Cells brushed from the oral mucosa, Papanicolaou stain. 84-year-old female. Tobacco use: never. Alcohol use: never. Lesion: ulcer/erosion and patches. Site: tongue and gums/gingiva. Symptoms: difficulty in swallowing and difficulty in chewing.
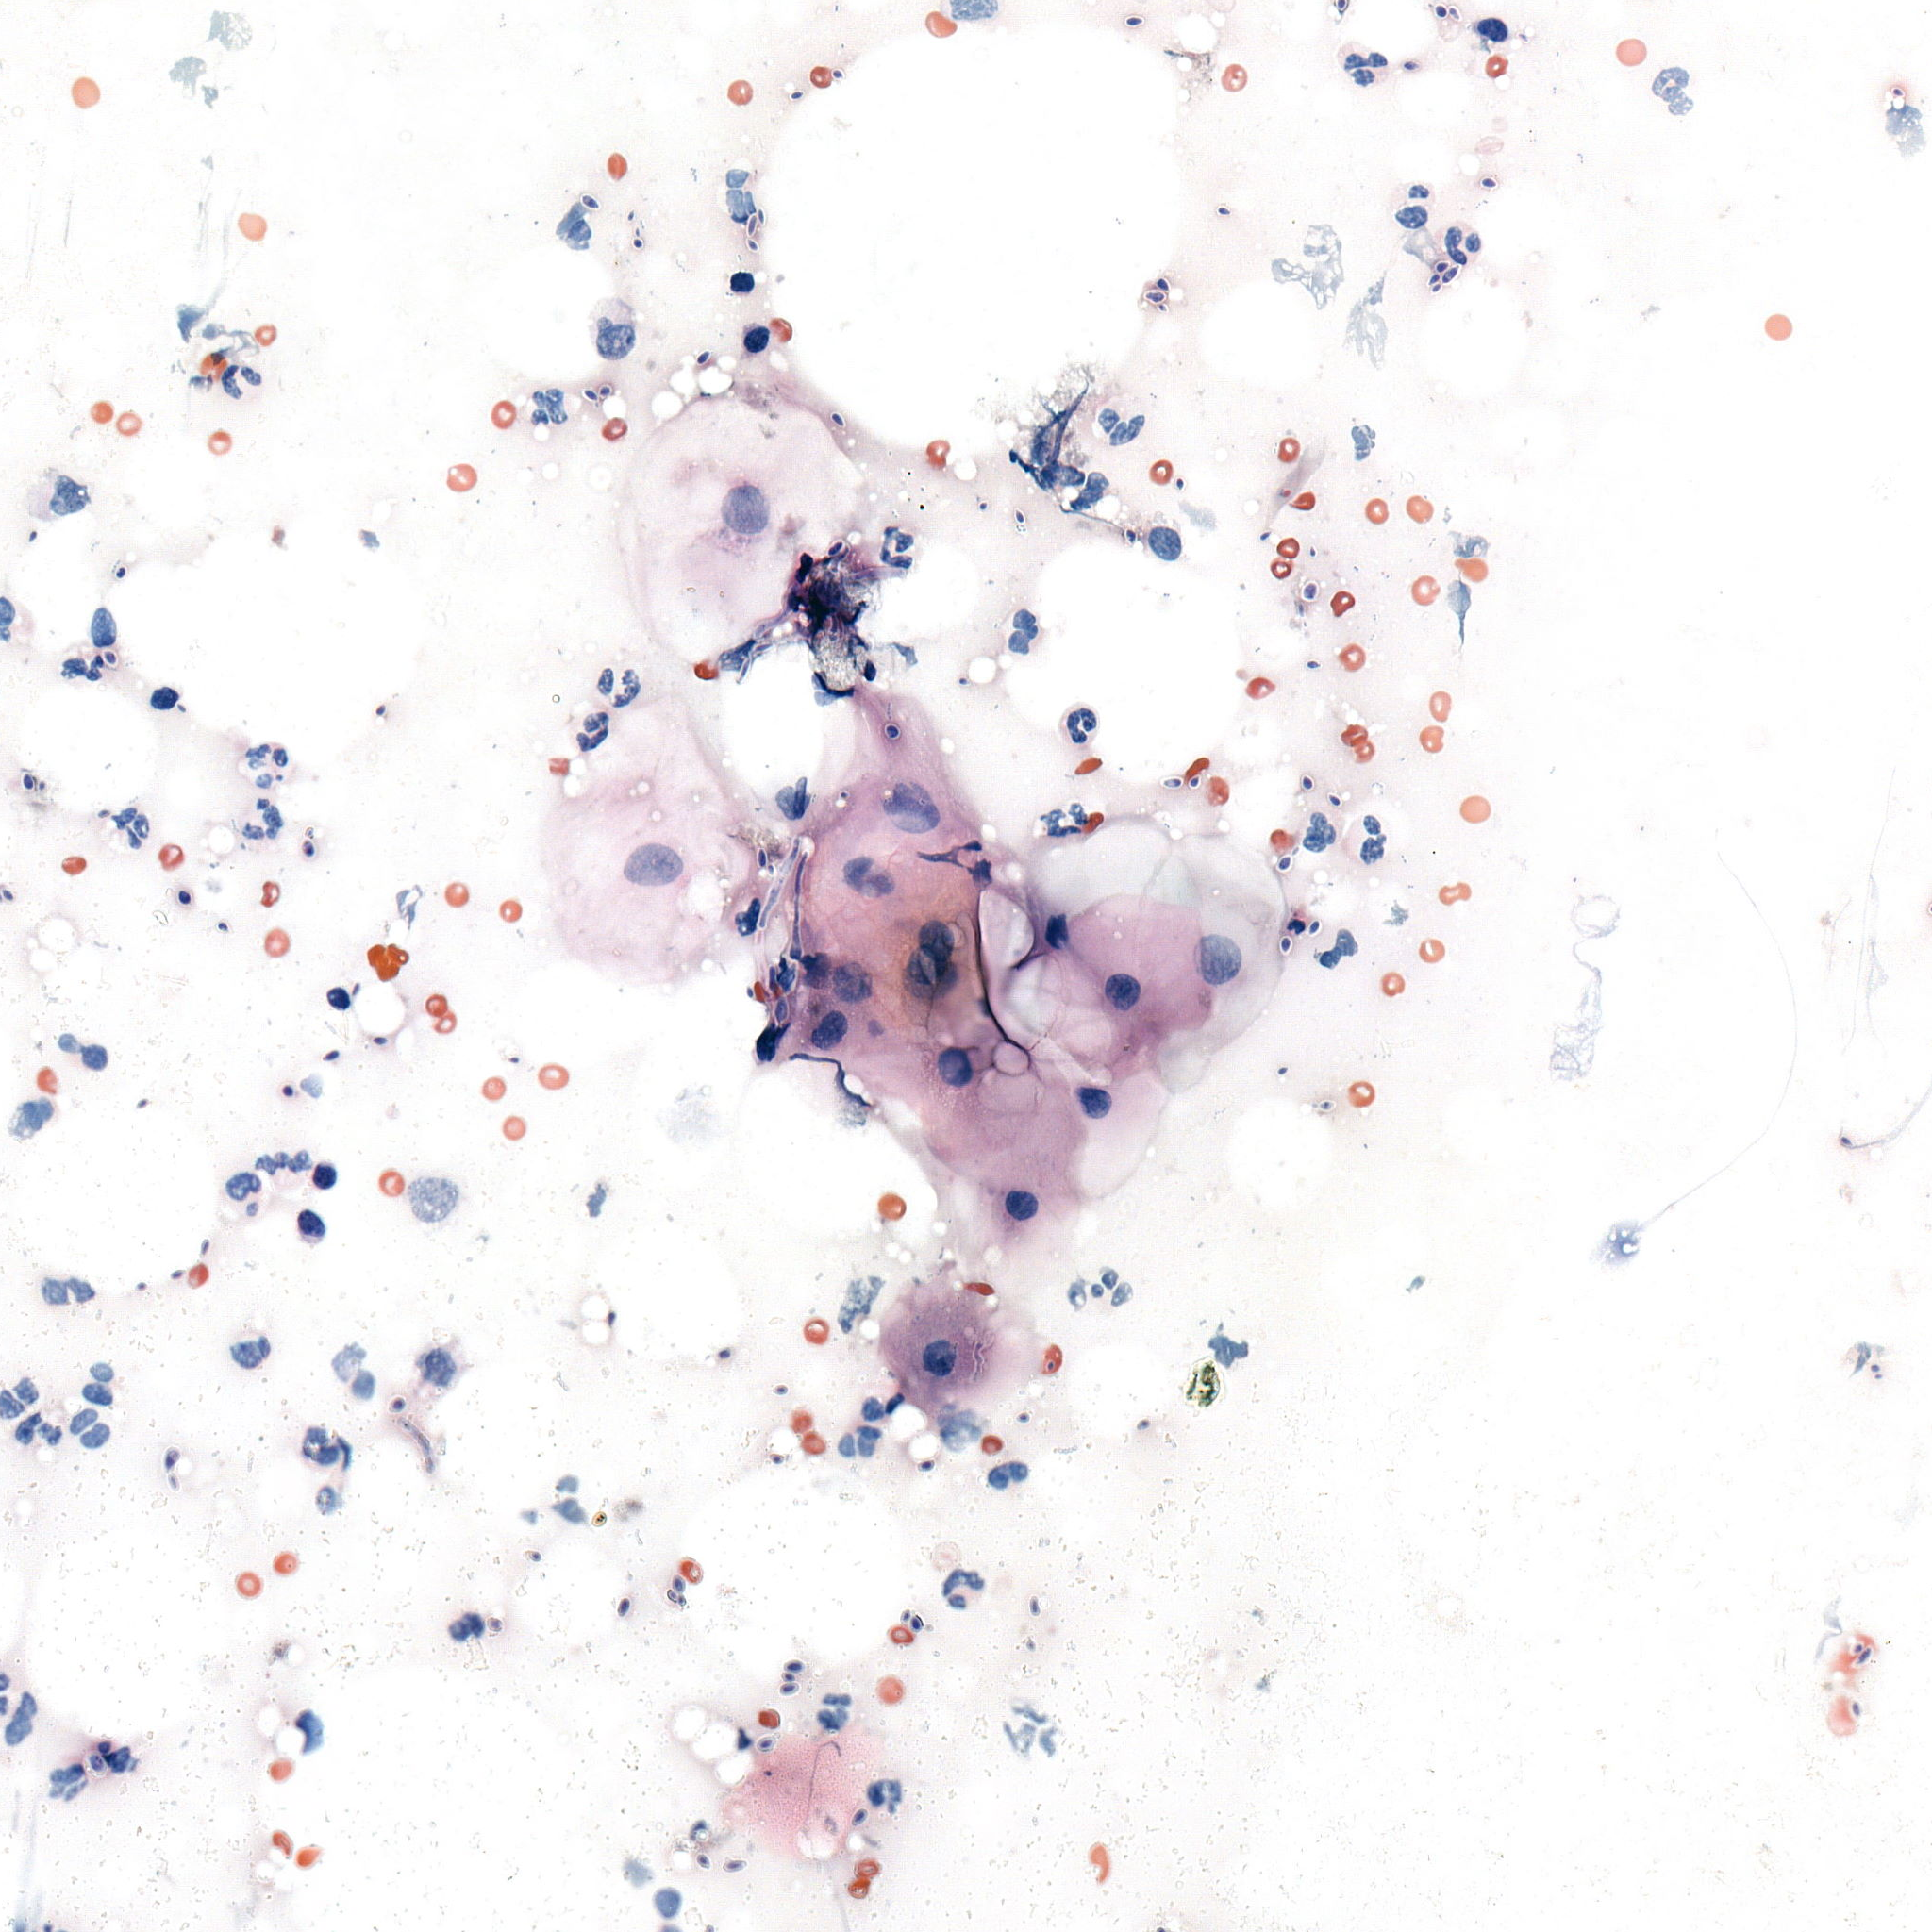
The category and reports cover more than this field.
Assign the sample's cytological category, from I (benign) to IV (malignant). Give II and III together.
Category II or III: mild changes up to atypical or suspicious cells, not definitely malignant.
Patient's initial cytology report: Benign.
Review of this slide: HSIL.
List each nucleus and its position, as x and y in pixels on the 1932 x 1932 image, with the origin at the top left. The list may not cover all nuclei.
Nuclei: x=745, y=509; x=912, y=808; x=653, y=864; x=871, y=877; x=936, y=939; x=1220, y=959; x=929, y=966; x=854, y=984; x=1123, y=991; x=829, y=1030; x=954, y=1067; x=1093, y=1102; x=1021, y=1205; x=939, y=1358